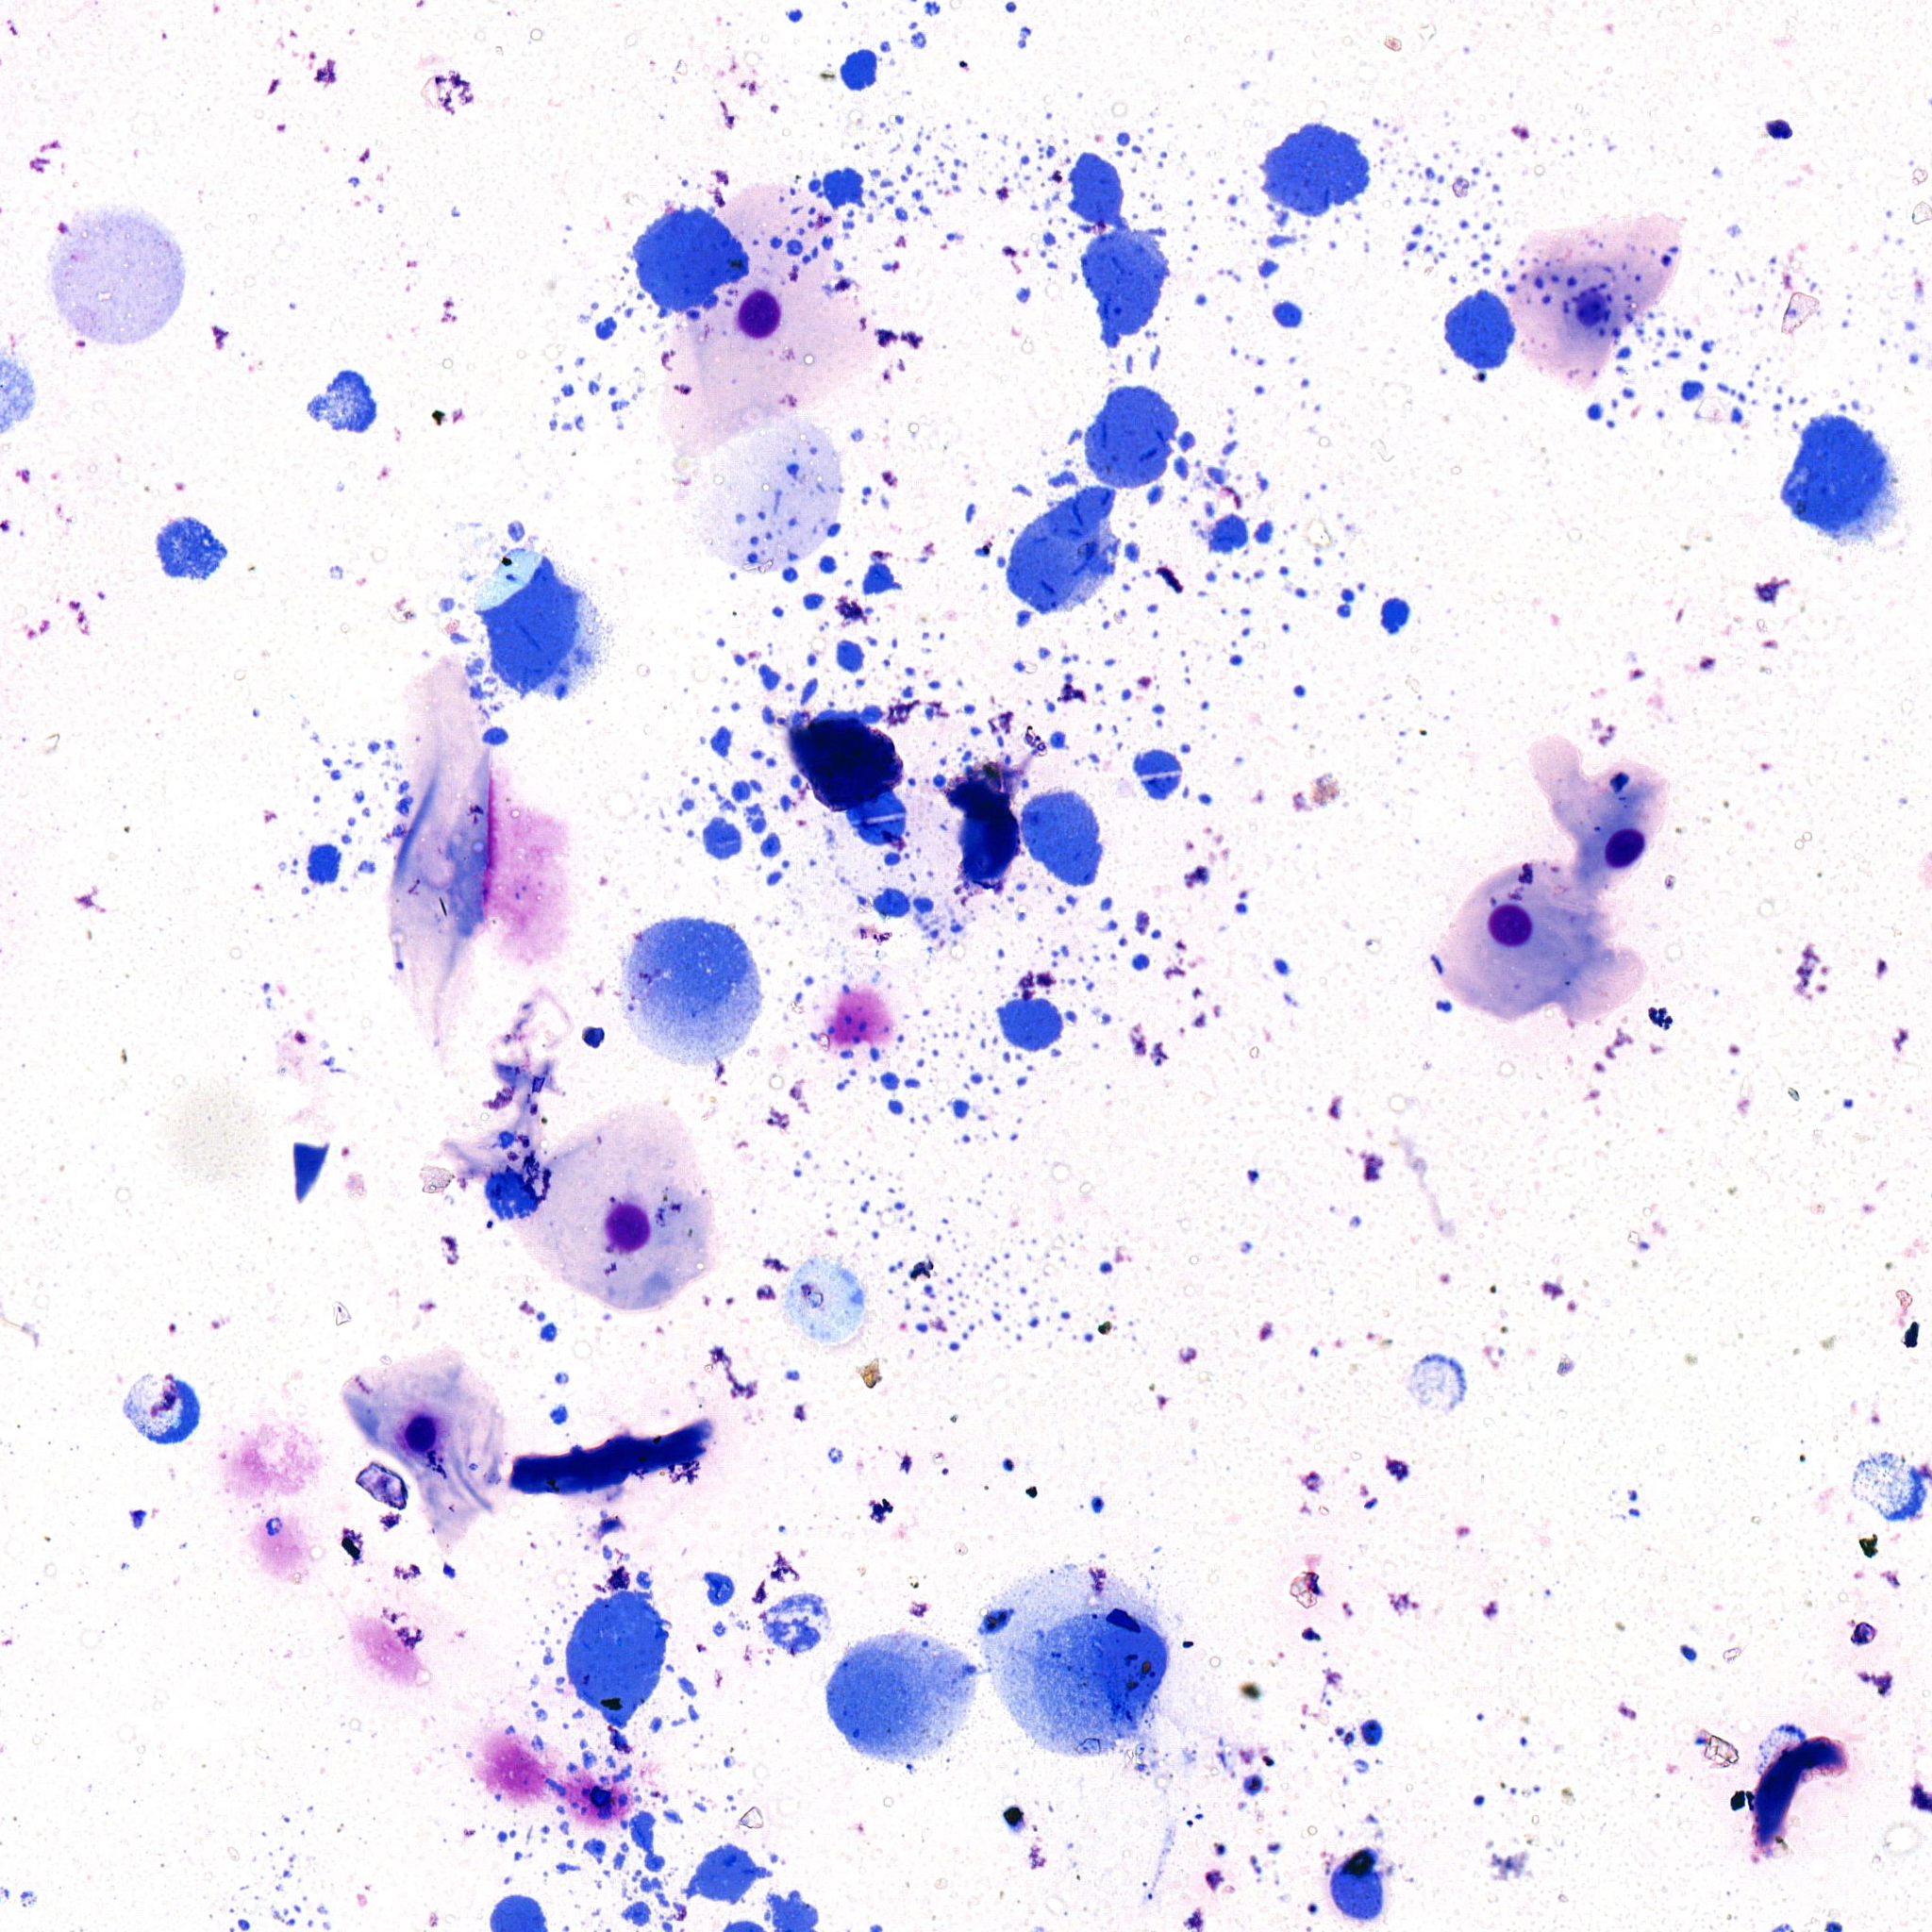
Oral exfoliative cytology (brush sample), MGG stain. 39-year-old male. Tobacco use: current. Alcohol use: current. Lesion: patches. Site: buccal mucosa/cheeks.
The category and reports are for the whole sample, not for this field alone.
Cytological category of the sample: I of IV, normal or benign squamous epithelial cells, no cytological atypia.
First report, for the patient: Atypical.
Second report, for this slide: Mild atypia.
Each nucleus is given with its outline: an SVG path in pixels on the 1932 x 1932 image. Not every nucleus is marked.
1. Nucleus: d="M1572 297V300L1574 302L1575 317L1583 325H1592L1601 319L1607 320L1609 310L1605 308V296L1597 291L1596 287H1590L1580 291L1577 296Z"
2. Nucleus: d="M737 317L739 327L742 332L752 337H766L777 328L780 322L781 308L775 297L770 291L763 289L755 290L742 299Z"
3. Nucleus: d="M1605 846V858L1607 866L1614 868L1625 867L1633 863L1641 856L1645 845V839L1643 834L1636 828H1622L1610 835Z"
4. Nucleus: d="M1488 917V930L1491 936L1497 942L1505 946H1517L1530 938L1532 931L1530 915L1526 909L1518 905H1499L1491 911Z"
5. Nucleus: d="M604 1220L605 1234L608 1241L605 1248L607 1252L618 1250L619 1254L629 1253L641 1248L647 1242L650 1235L649 1221L646 1211L638 1205L627 1202L611 1204L610 1208L607 1210Z"
6. Nucleus: d="M404 1429L406 1444L411 1449L426 1451L434 1443L436 1423L432 1417L415 1415L409 1419Z"